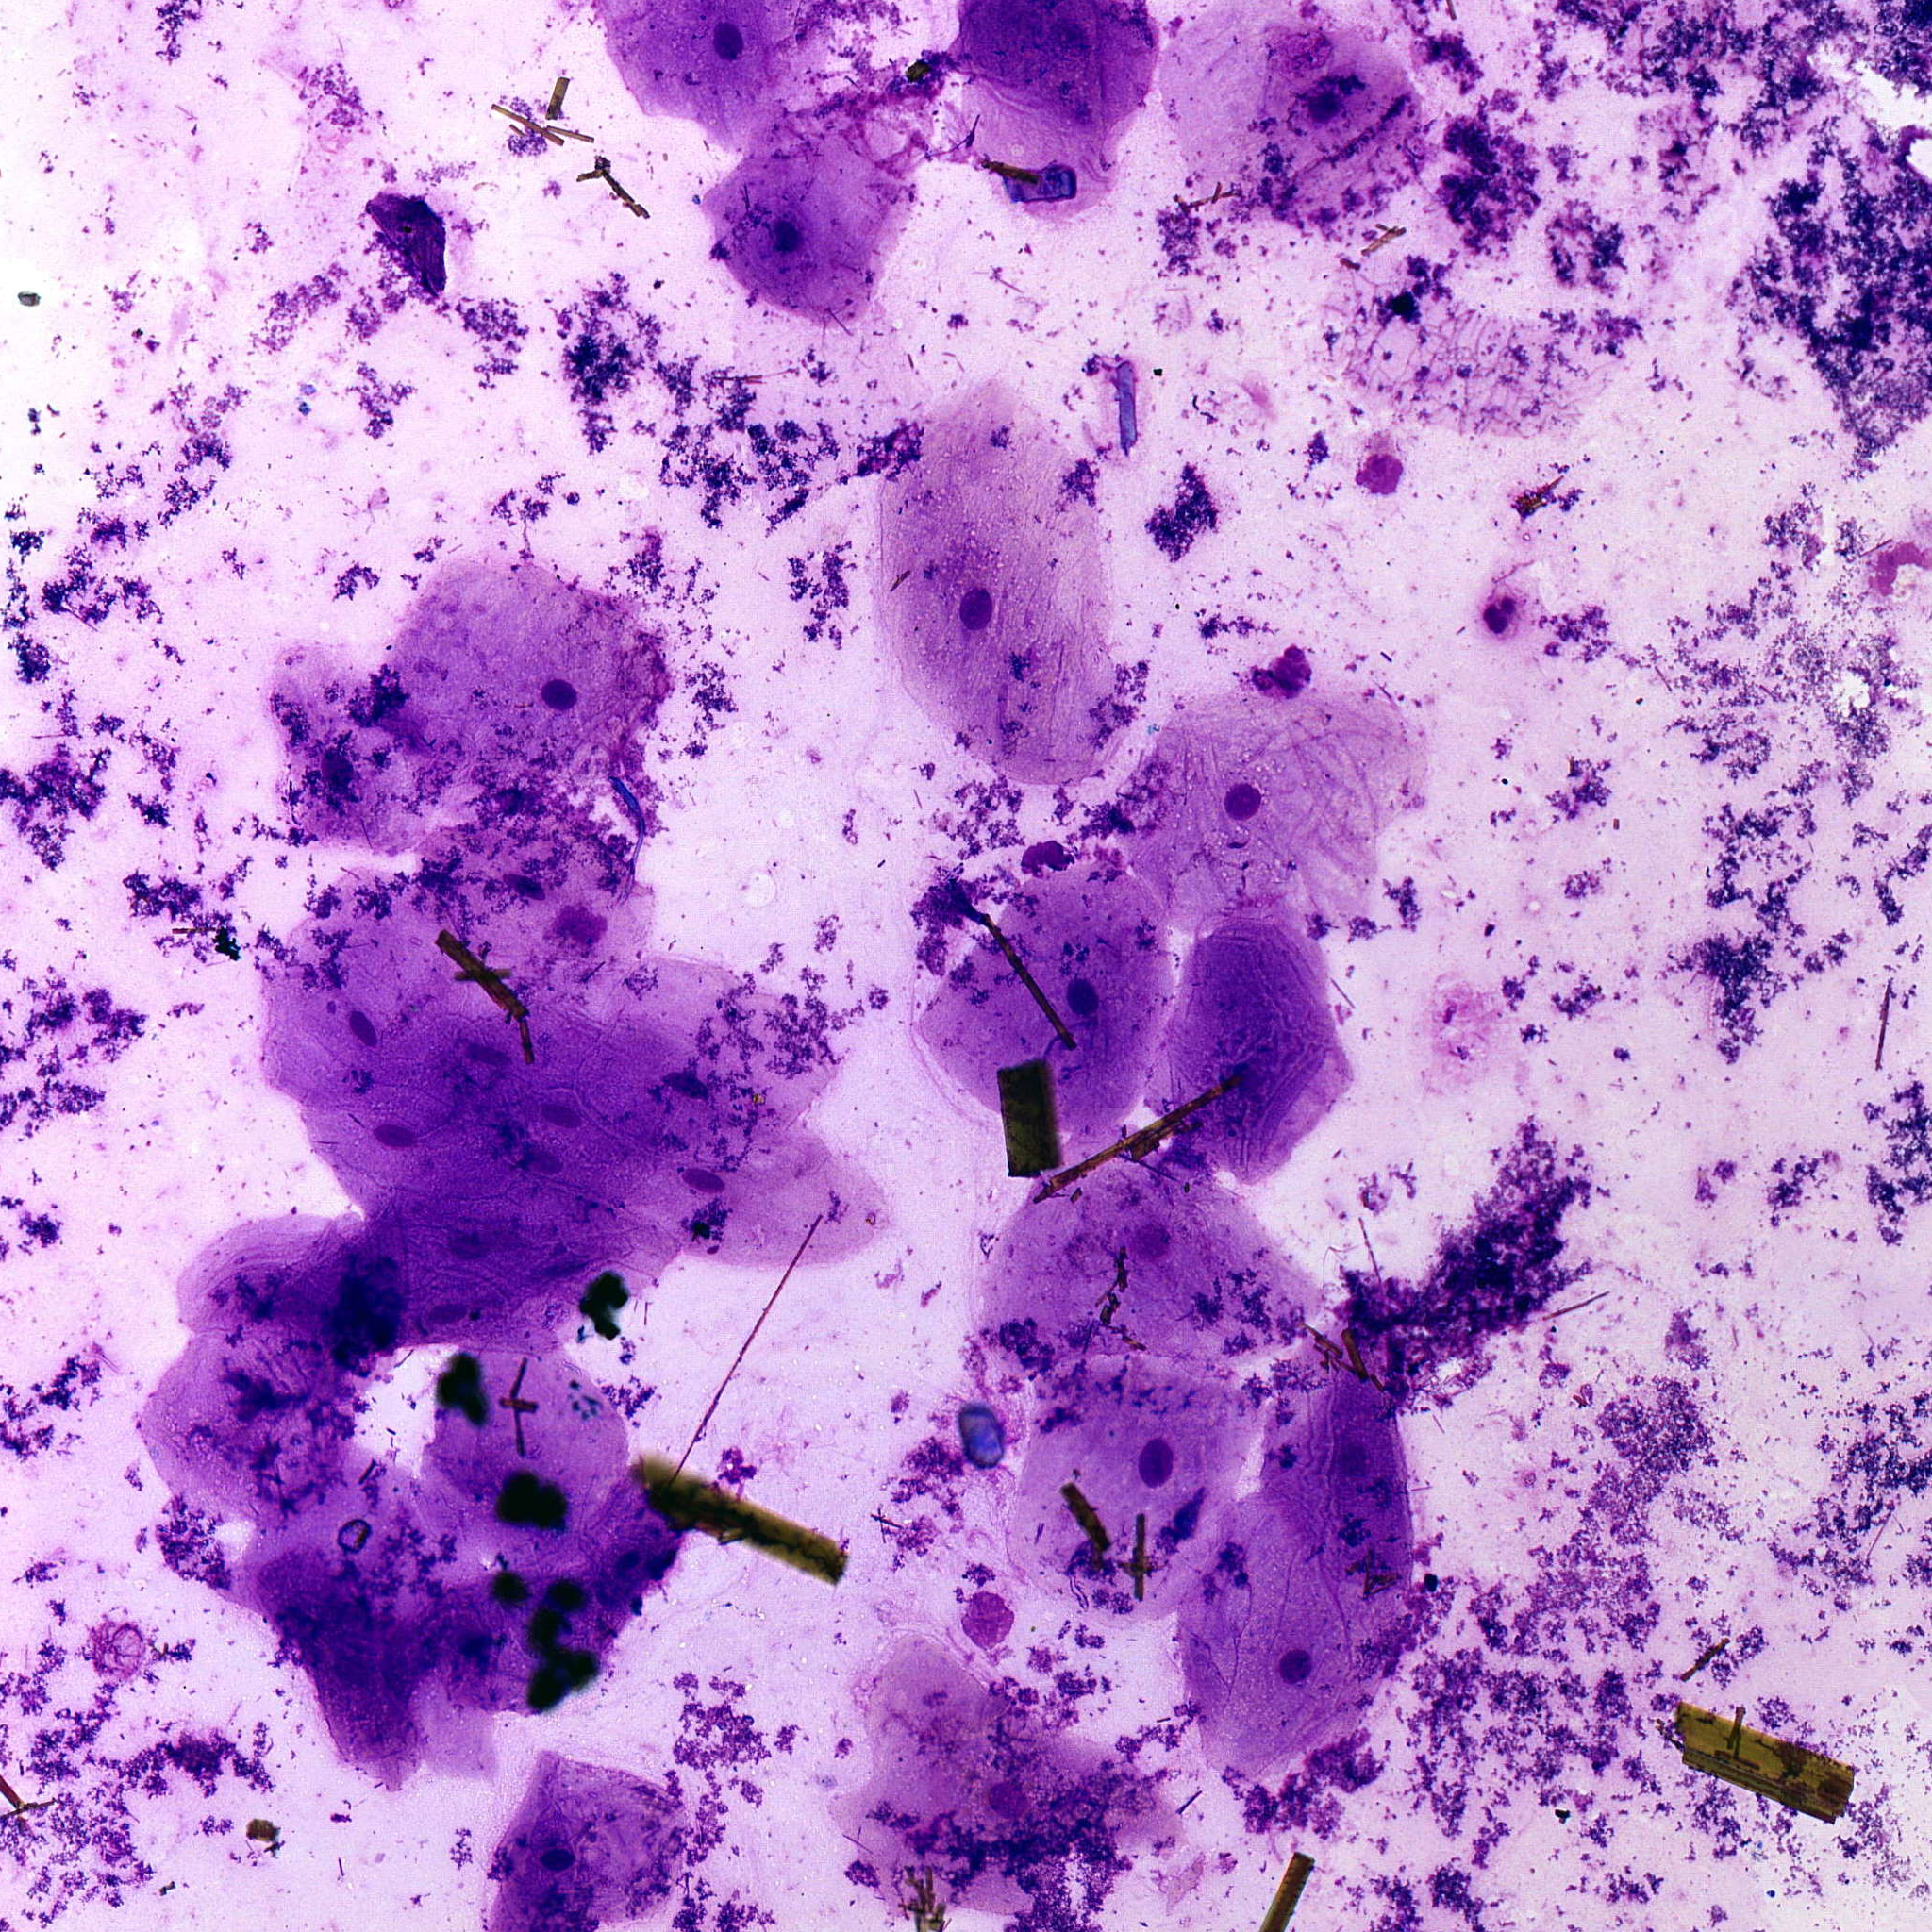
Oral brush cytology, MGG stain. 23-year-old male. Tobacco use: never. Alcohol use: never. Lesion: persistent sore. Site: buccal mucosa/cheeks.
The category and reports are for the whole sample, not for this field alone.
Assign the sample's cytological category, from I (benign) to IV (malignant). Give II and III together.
Category I: benign squamous cells without atypia.
Original report on the patient: Normal.
Later read of this slide: NILM.
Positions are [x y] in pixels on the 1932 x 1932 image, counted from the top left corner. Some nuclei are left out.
Nuclei: [728 42]; [1324 108]; [788 236]; [977 610]; [559 695]; [337 771]; [1242 801]; [524 887]; [1083 996]; [364 1030]; [686 1086]; [561 1116]; [394 1136]; [704 1180]; [1149 1243]; [1353 1460]; [1156 1464]; [1295 1666]; [1009 1801]; [558 1861]